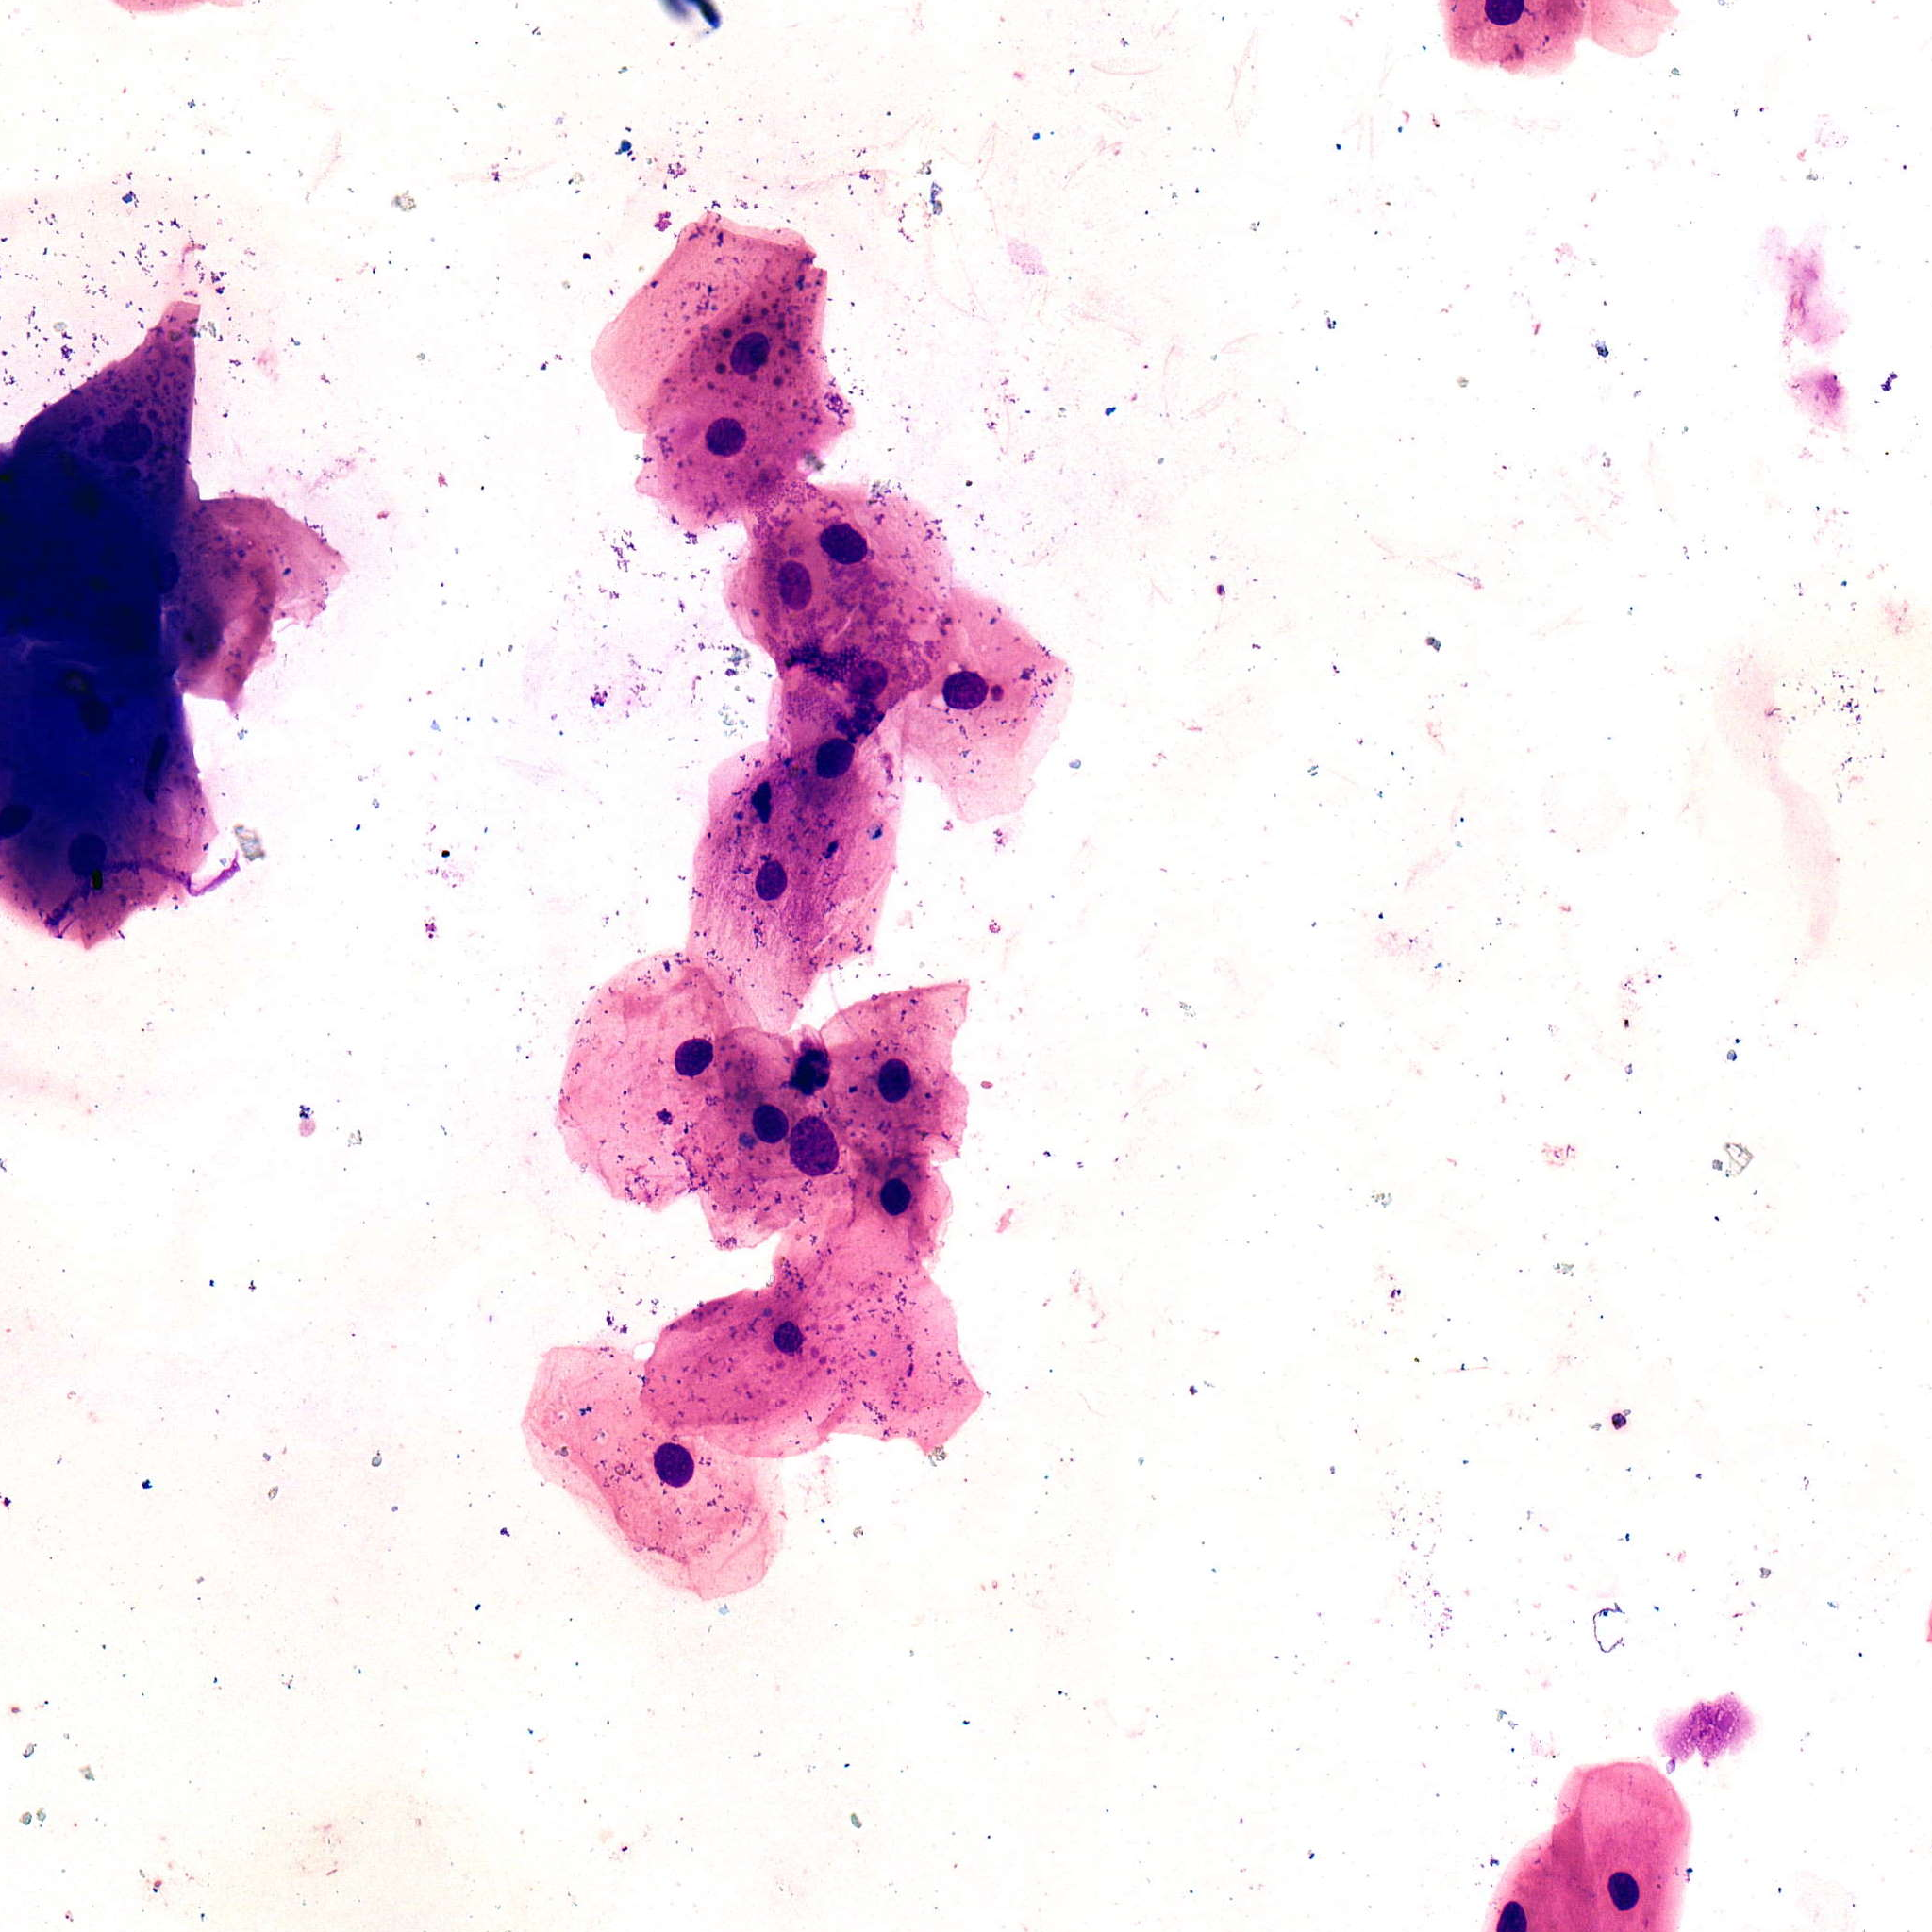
Cells brushed from the oral mucosa, MGG stain.
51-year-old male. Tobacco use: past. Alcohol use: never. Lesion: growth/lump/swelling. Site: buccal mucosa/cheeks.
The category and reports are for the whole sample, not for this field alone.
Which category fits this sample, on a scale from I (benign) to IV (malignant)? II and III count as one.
Category I: benign squamous cells without atypia.
Patient's initial cytology report: Normal.
Review of this slide: Normal.
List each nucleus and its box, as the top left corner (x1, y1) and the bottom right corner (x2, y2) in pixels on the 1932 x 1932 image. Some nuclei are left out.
Nuclei: x1=1486, y1=0, x2=1524, y2=25; x1=729, y1=332, x2=769, y2=374; x1=705, y1=417, x2=745, y2=456; x1=106, y1=422, x2=151, y2=458; x1=821, y1=525, x2=867, y2=563; x1=154, y1=554, x2=177, y2=591; x1=777, y1=560, x2=811, y2=609; x1=851, y1=662, x2=886, y2=695; x1=941, y1=670, x2=988, y2=709; x1=815, y1=738, x2=854, y2=778; x1=0, y1=807, x2=31, y2=837; x1=70, y1=836, x2=104, y2=878; x1=755, y1=859, x2=786, y2=899; x1=675, y1=1038, x2=712, y2=1076; x1=875, y1=1058, x2=911, y2=1102; x1=752, y1=1103, x2=788, y2=1142; x1=789, y1=1116, x2=839, y2=1176; x1=880, y1=1178, x2=911, y2=1215; x1=773, y1=1321, x2=804, y2=1355; x1=654, y1=1442, x2=693, y2=1487; x1=1607, y1=1872, x2=1638, y2=1910; x1=1497, y1=1902, x2=1527, y2=1932